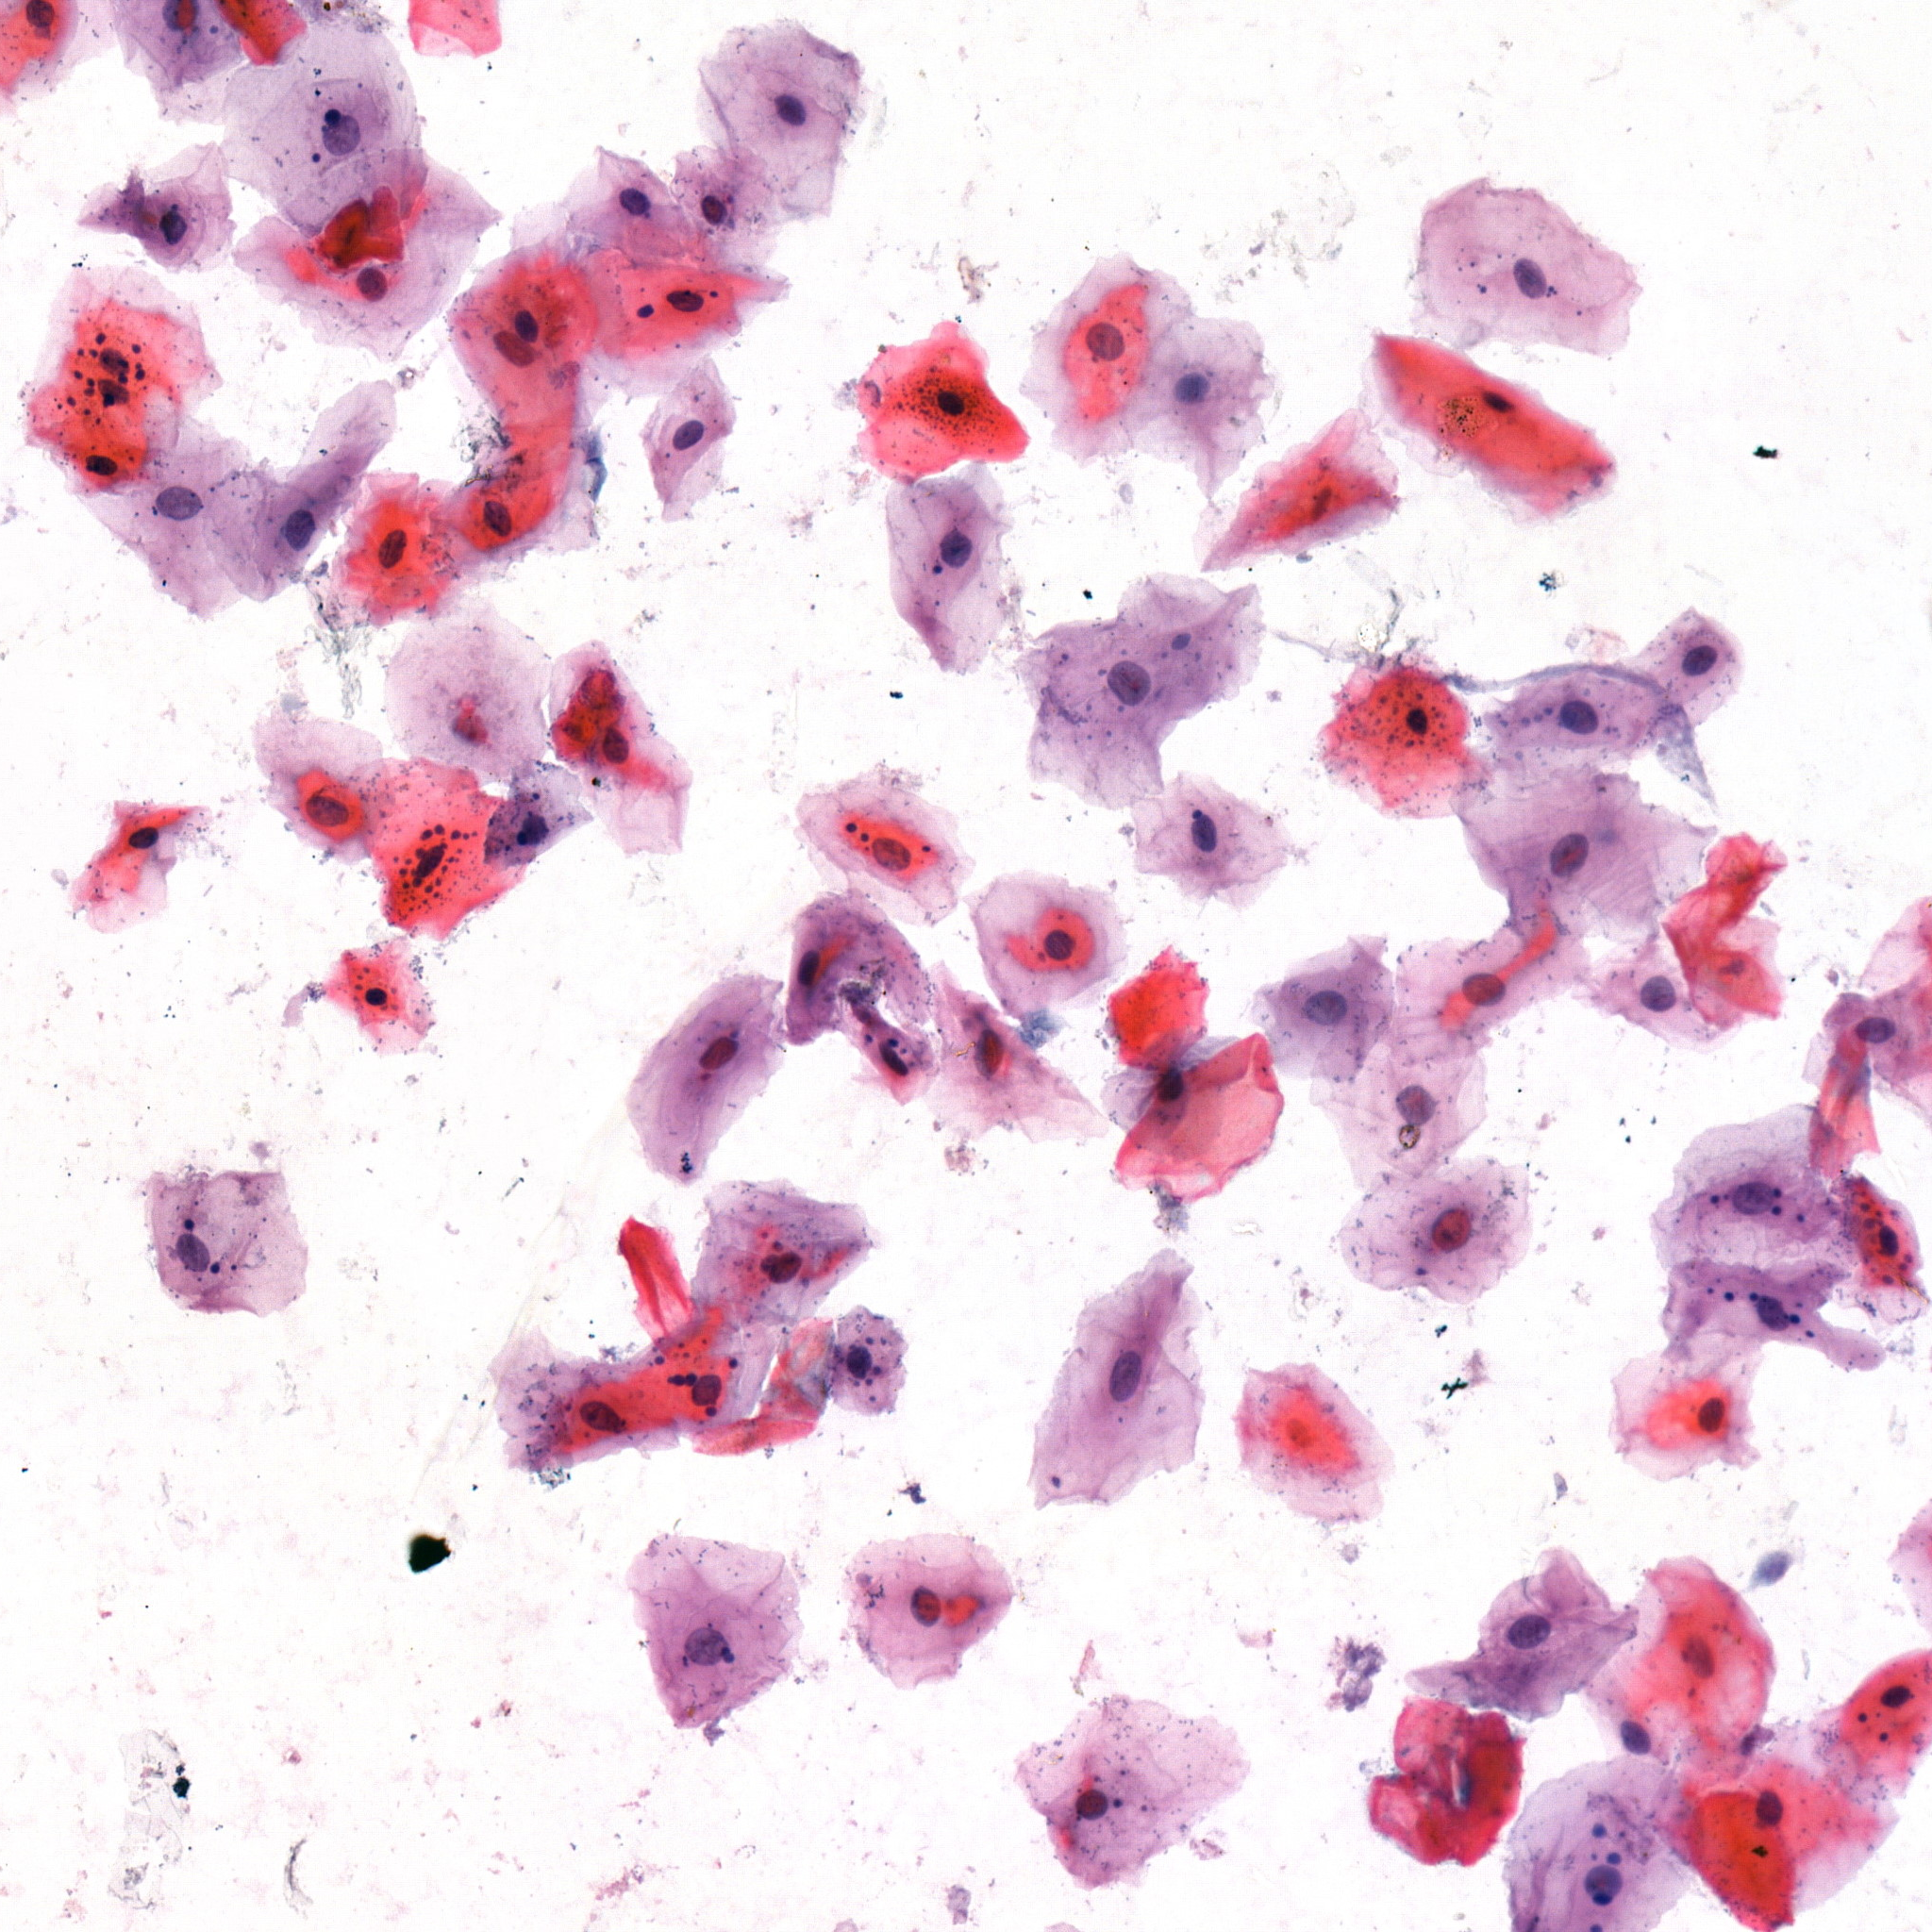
Brush smear from the mouth, Pap stain.
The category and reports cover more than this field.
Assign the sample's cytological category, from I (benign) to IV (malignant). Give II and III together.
Category I: benign squamous cells without atypia.
Patient's initial cytology report: Superficial squamous epithelial cells in an amorphous background.
Review of this slide: Superficial cells in amorphous background, NILM.
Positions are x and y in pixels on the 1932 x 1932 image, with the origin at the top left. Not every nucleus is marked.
Nuclei: x=181, y=14; x=40, y=17; x=791, y=110; x=341, y=135; x=634, y=202; x=714, y=209; x=174, y=225; x=1530, y=278; x=372, y=283; x=684, y=300; x=525, y=326; x=1105, y=340; x=1191, y=388; x=951, y=402; x=688, y=434; x=101, y=466; x=177, y=503; x=497, y=518; x=298, y=530; x=957, y=548; x=391, y=549; x=1699, y=660; x=1128, y=683; x=1578, y=717; x=1416, y=721; x=615, y=745; x=329, y=813; x=1203, y=831; x=143, y=837; x=892, y=855; x=1569, y=855; x=430, y=861; x=1059, y=946; x=811, y=968; x=1483, y=989; x=1657, y=993; x=375, y=997; x=1325, y=1008; x=1875, y=1030; x=718, y=1054; x=990, y=1054; x=1169, y=1085; x=1416, y=1107; x=1753, y=1199; x=1451, y=1229; x=1889, y=1241; x=192, y=1253; x=781, y=1266; x=1774, y=1312; x=858, y=1363; x=1125, y=1376; x=707, y=1390; x=600, y=1416; x=1710, y=1416; x=926, y=1606; x=1528, y=1632; x=708, y=1645; x=1697, y=1656; x=1896, y=1697; x=1635, y=1737; x=1092, y=1803; x=1769, y=1808; x=1603, y=1884